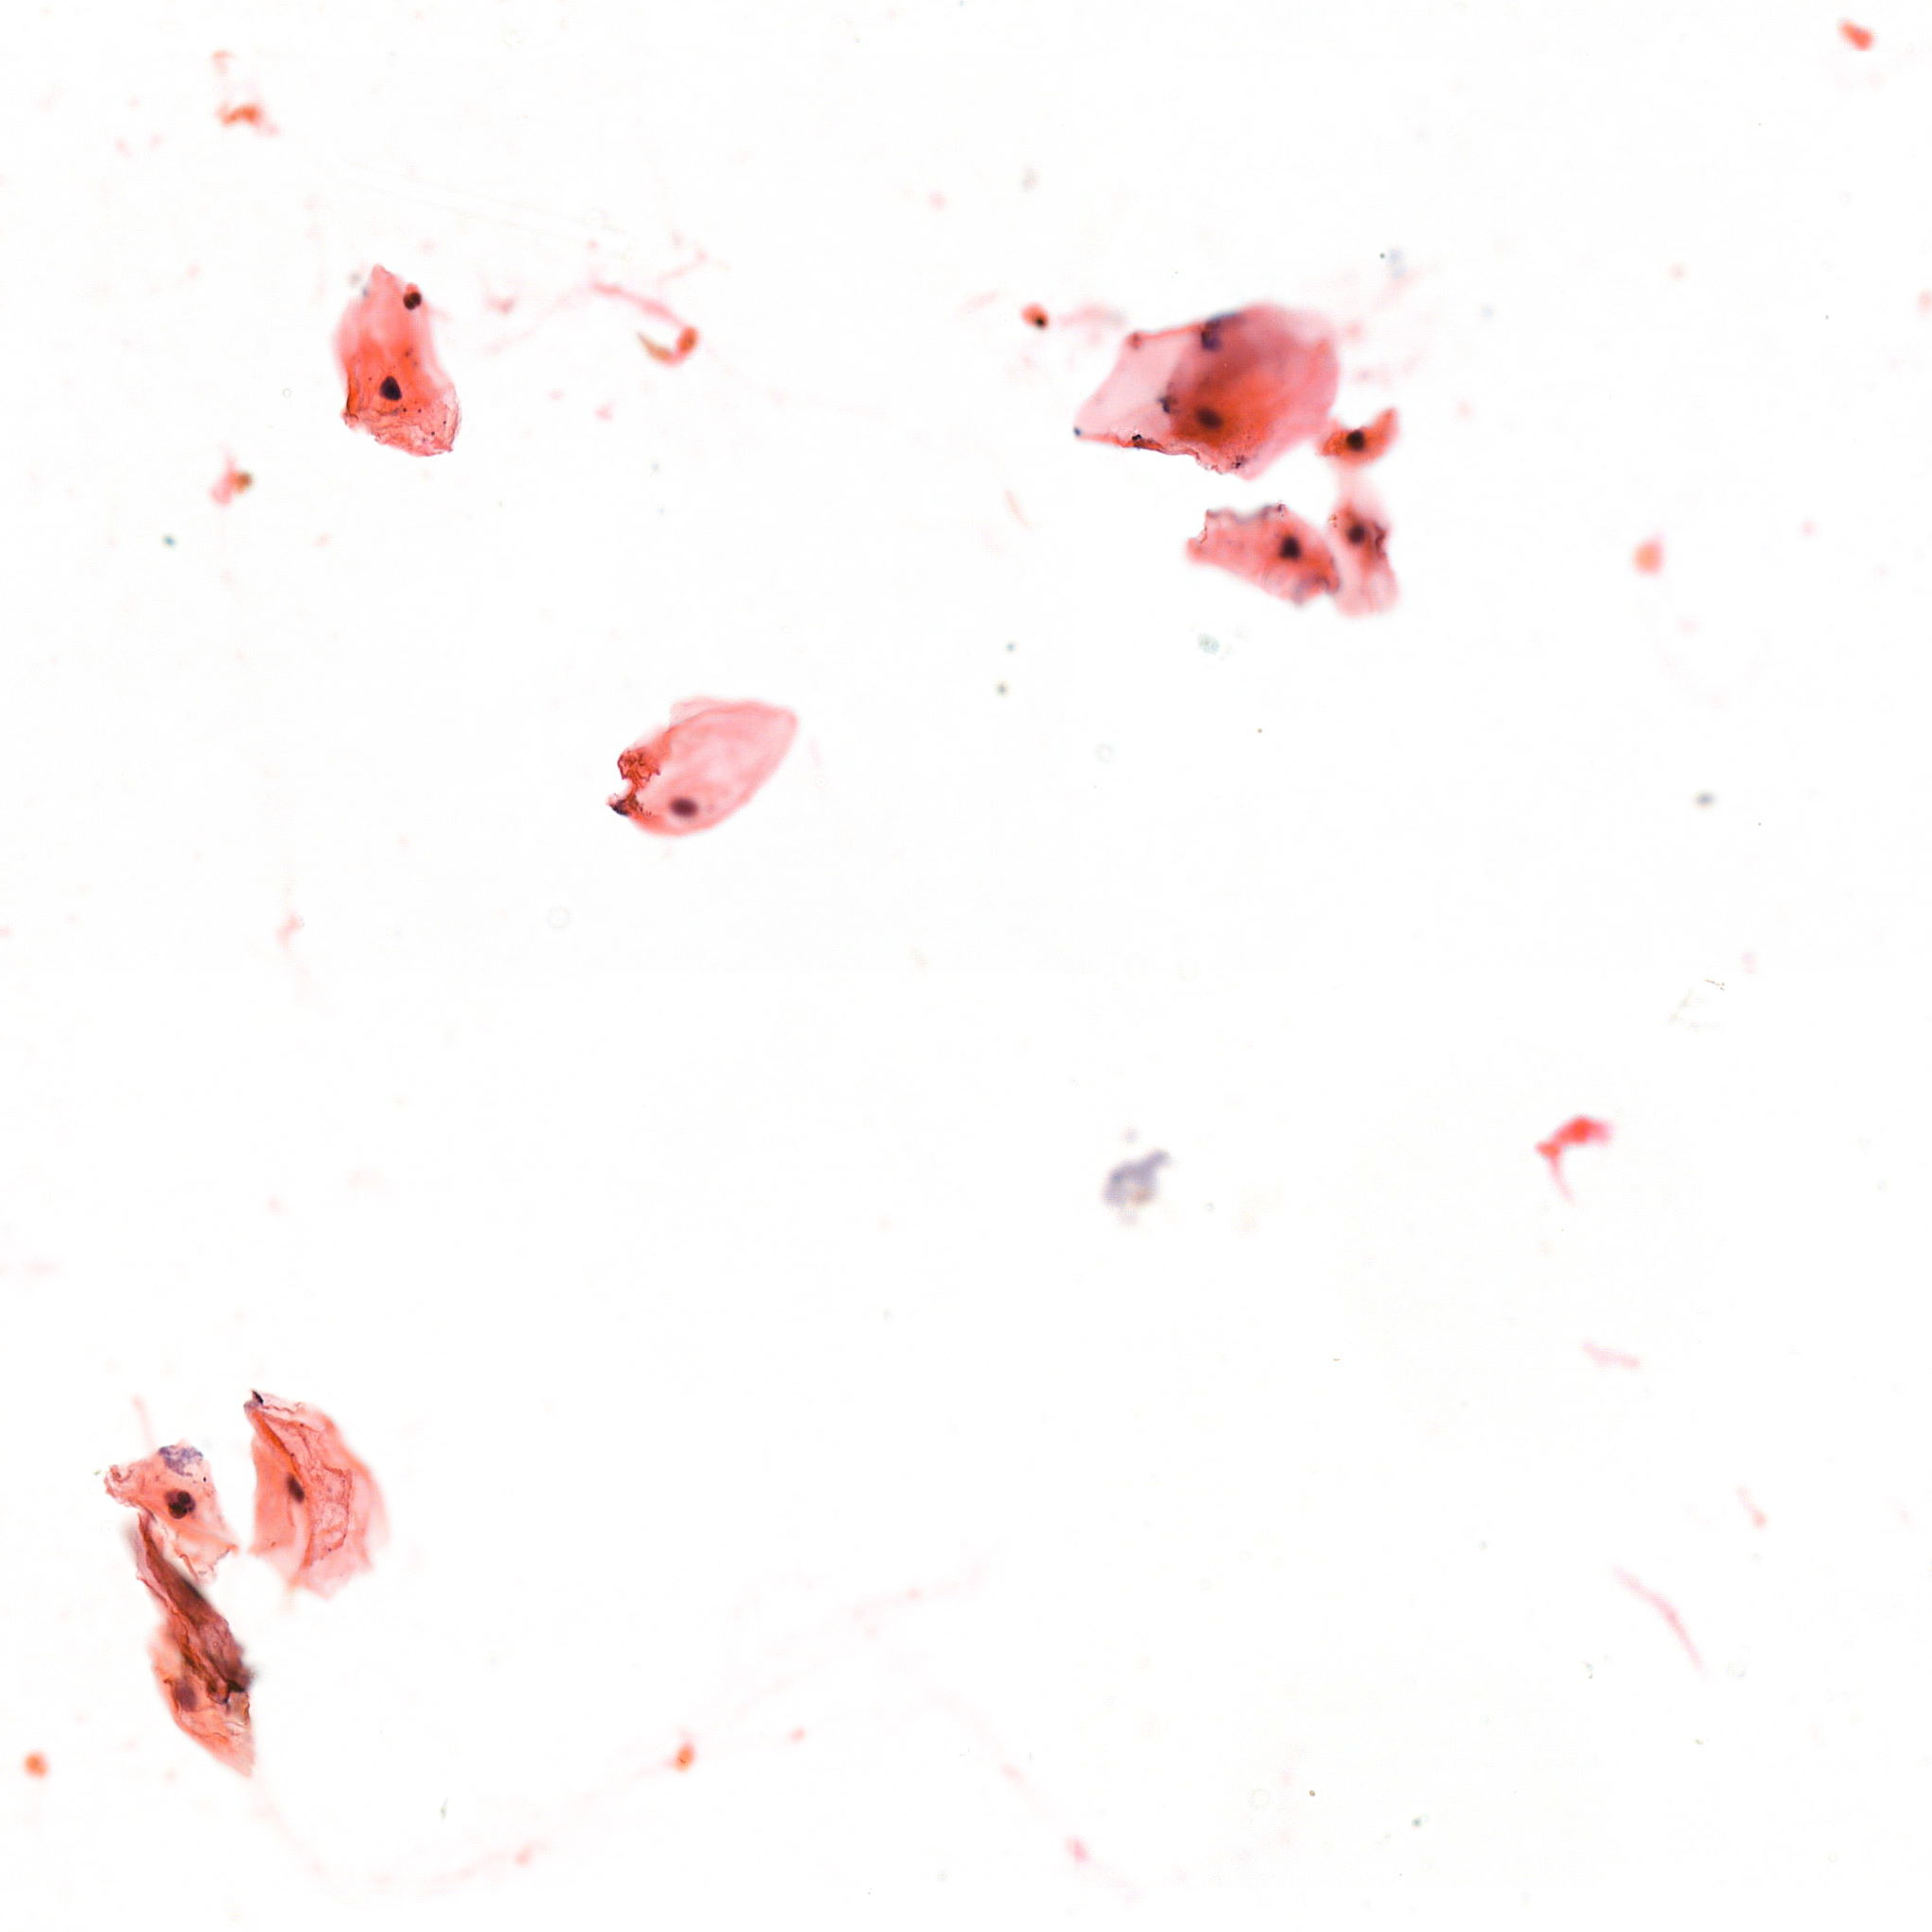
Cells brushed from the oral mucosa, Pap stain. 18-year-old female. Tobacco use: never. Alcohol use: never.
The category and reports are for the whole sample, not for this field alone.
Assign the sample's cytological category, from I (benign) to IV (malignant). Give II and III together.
Category I: normal or benign squamous epithelial cells, no cytological atypia.
Original report on the patient: Normal.
Later read of this slide: NILM.
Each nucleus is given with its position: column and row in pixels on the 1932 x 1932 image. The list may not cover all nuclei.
Nuclei: column 390, row 388; column 1209, row 418; column 1355, row 440; column 1356, row 533; column 1290, row 546; column 683, row 807; column 295, row 1487; column 180, row 1504